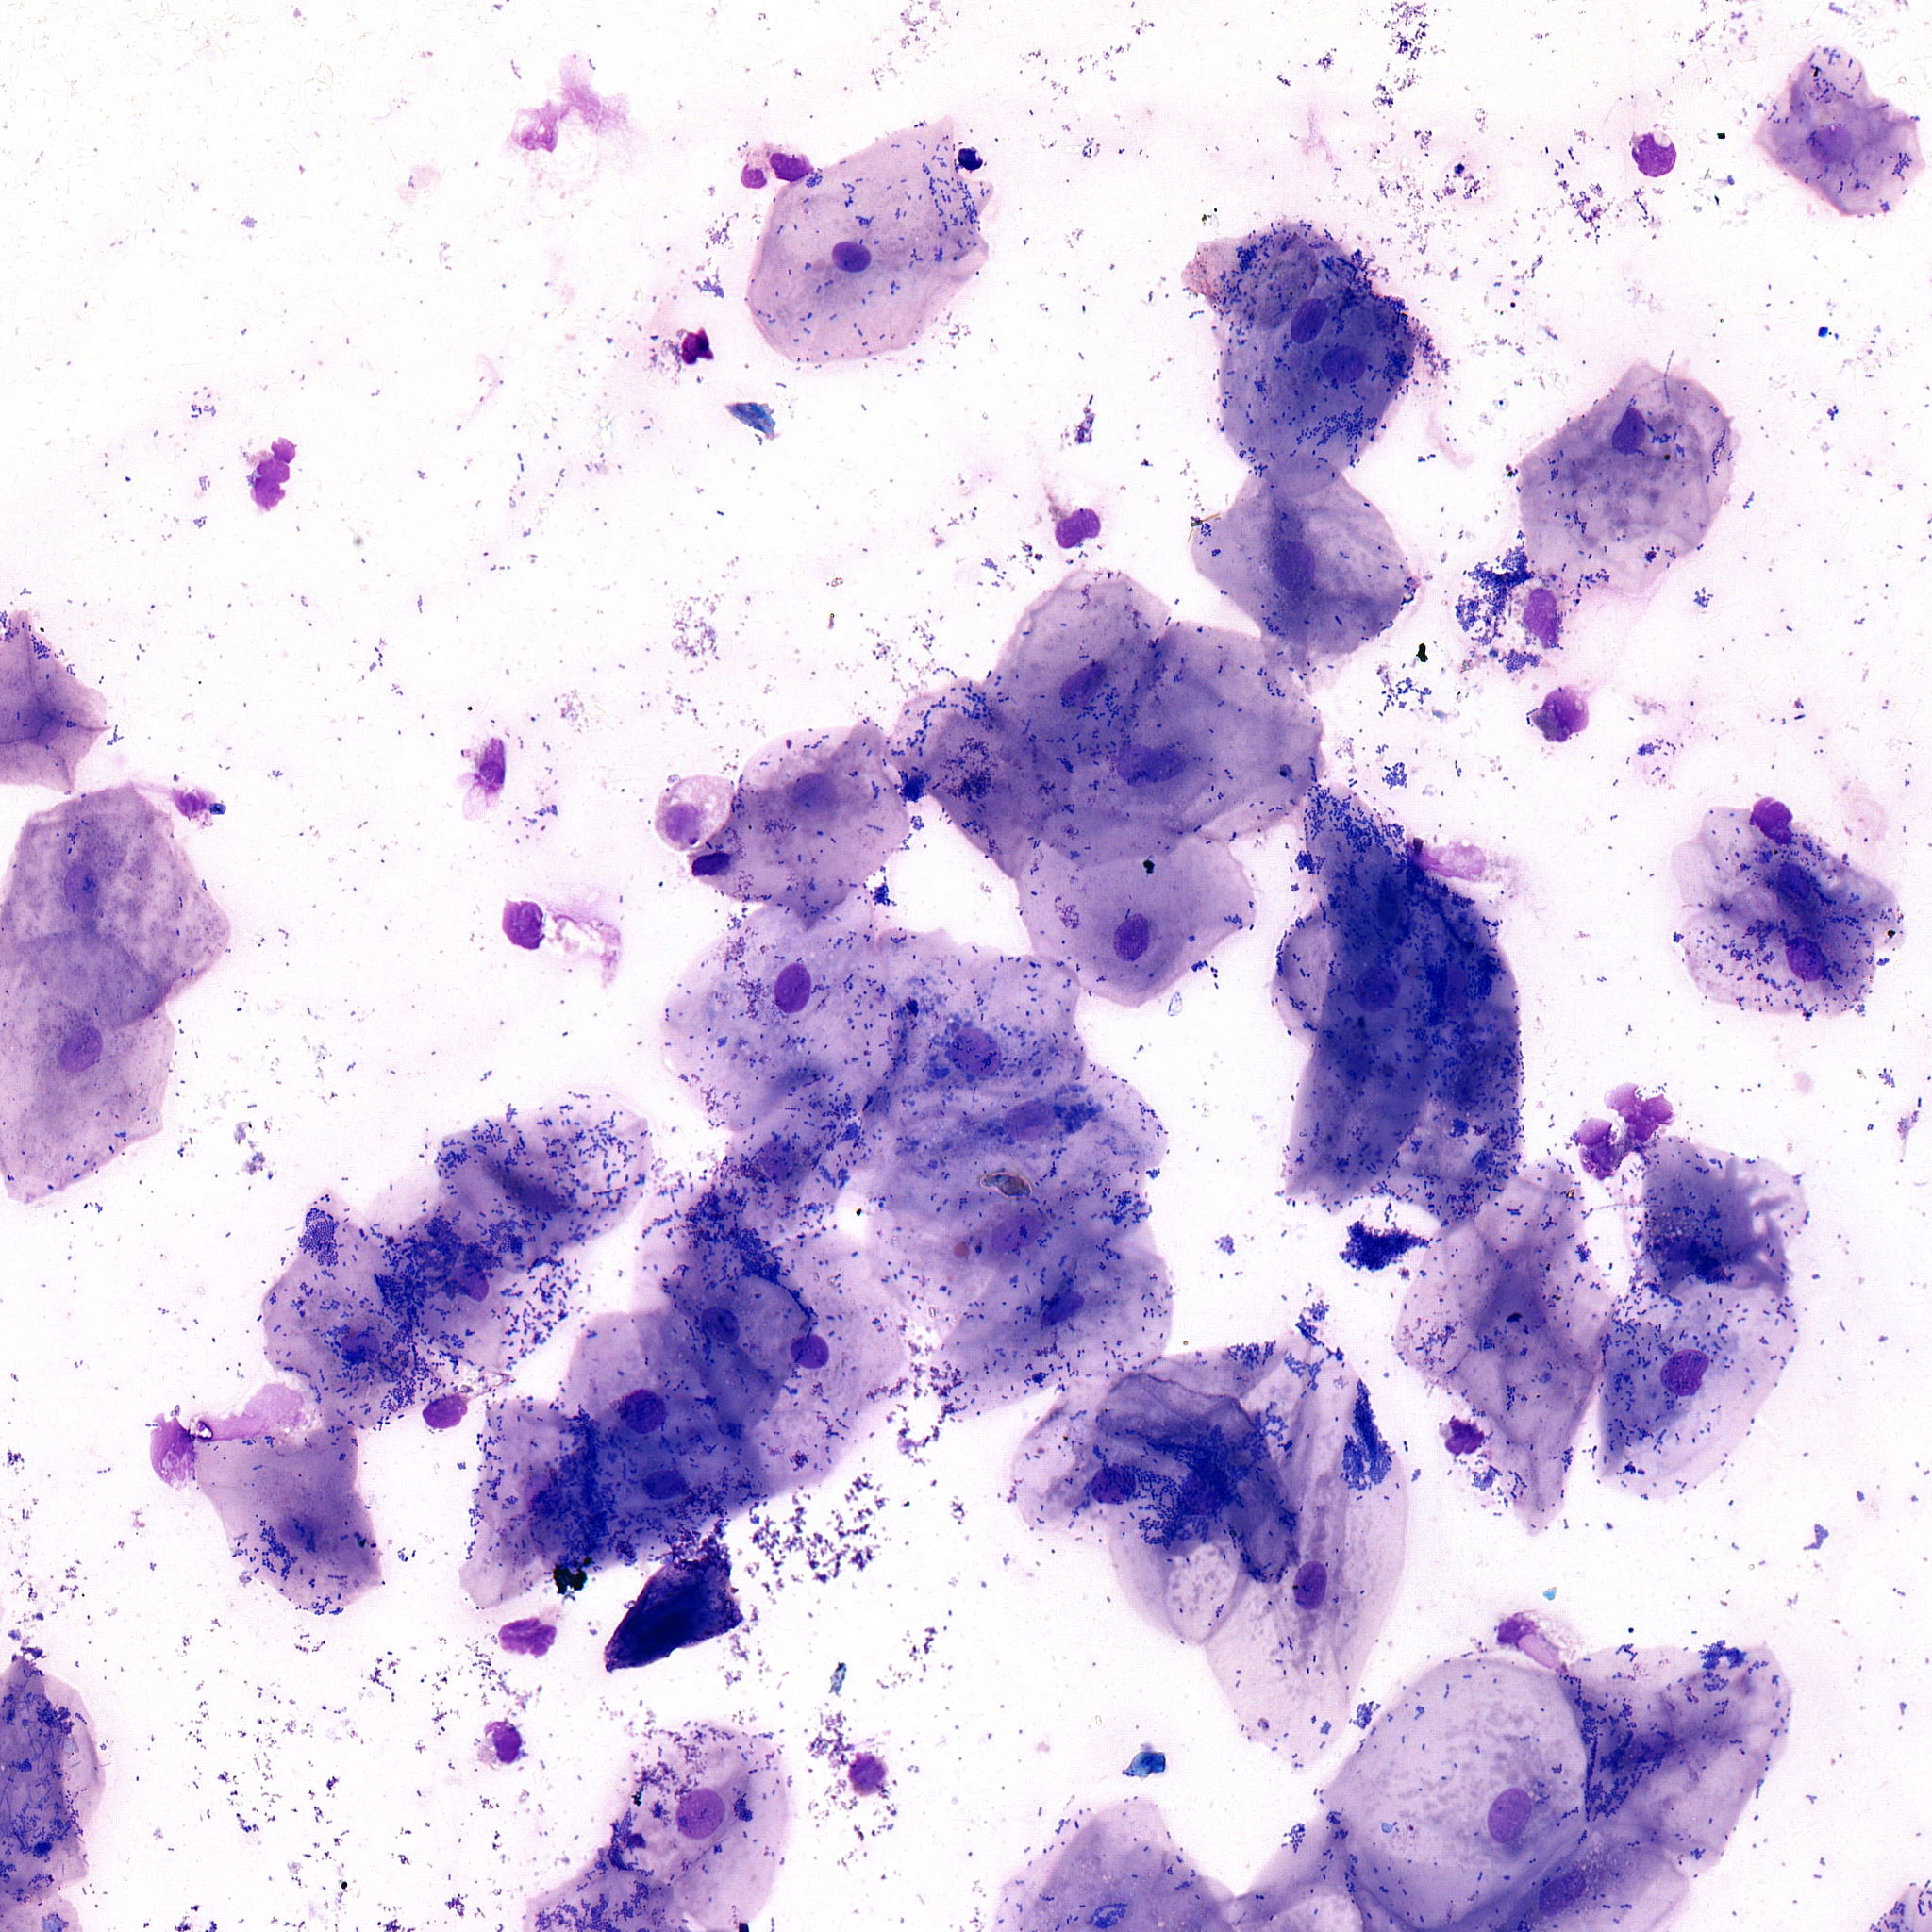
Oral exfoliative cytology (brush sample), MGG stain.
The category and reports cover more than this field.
Sample category I (scale I to IV): benign squamous cells without atypia.
Original report on the patient: Normal.
Later read of this slide: Inflammation.
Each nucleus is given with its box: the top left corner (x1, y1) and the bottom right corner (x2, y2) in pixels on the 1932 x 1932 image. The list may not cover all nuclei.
Nuclei: x1=1808, y1=125, x2=1852, y2=163; x1=831, y1=241, x2=870, y2=273; x1=1291, y1=298, x2=1328, y2=342; x1=1323, y1=347, x2=1365, y2=383; x1=1611, y1=408, x2=1645, y2=454; x1=1269, y1=540, x2=1314, y2=590; x1=1059, y1=659, x2=1109, y2=708; x1=25, y1=693, x2=59, y2=745; x1=1112, y1=743, x2=1188, y2=783; x1=790, y1=772, x2=836, y2=810; x1=665, y1=806, x2=702, y2=841; x1=62, y1=862, x2=97, y2=913; x1=1113, y1=913, x2=1149, y2=960; x1=1785, y1=939, x2=1824, y2=982; x1=774, y1=962, x2=809, y2=1011; x1=1354, y1=966, x2=1397, y2=1011; x1=58, y1=1027, x2=101, y2=1072; x1=949, y1=1028, x2=1001, y2=1081; x1=1004, y1=1102, x2=1054, y2=1141; x1=991, y1=1214, x2=1043, y2=1251; x1=448, y1=1266, x2=494, y2=1301; x1=1041, y1=1290, x2=1083, y2=1327; x1=698, y1=1306, x2=739, y2=1346; x1=337, y1=1328, x2=378, y2=1364; x1=791, y1=1327, x2=828, y2=1368; x1=1659, y1=1349, x2=1708, y2=1396; x1=617, y1=1389, x2=667, y2=1433; x1=641, y1=1470, x2=688, y2=1499; x1=1091, y1=1467, x2=1134, y2=1504; x1=278, y1=1515, x2=325, y2=1549; x1=1292, y1=1561, x2=1326, y2=1609; x1=675, y1=1789, x2=724, y2=1839; x1=1487, y1=1788, x2=1533, y2=1842; x1=1539, y1=1873, x2=1586, y2=1915